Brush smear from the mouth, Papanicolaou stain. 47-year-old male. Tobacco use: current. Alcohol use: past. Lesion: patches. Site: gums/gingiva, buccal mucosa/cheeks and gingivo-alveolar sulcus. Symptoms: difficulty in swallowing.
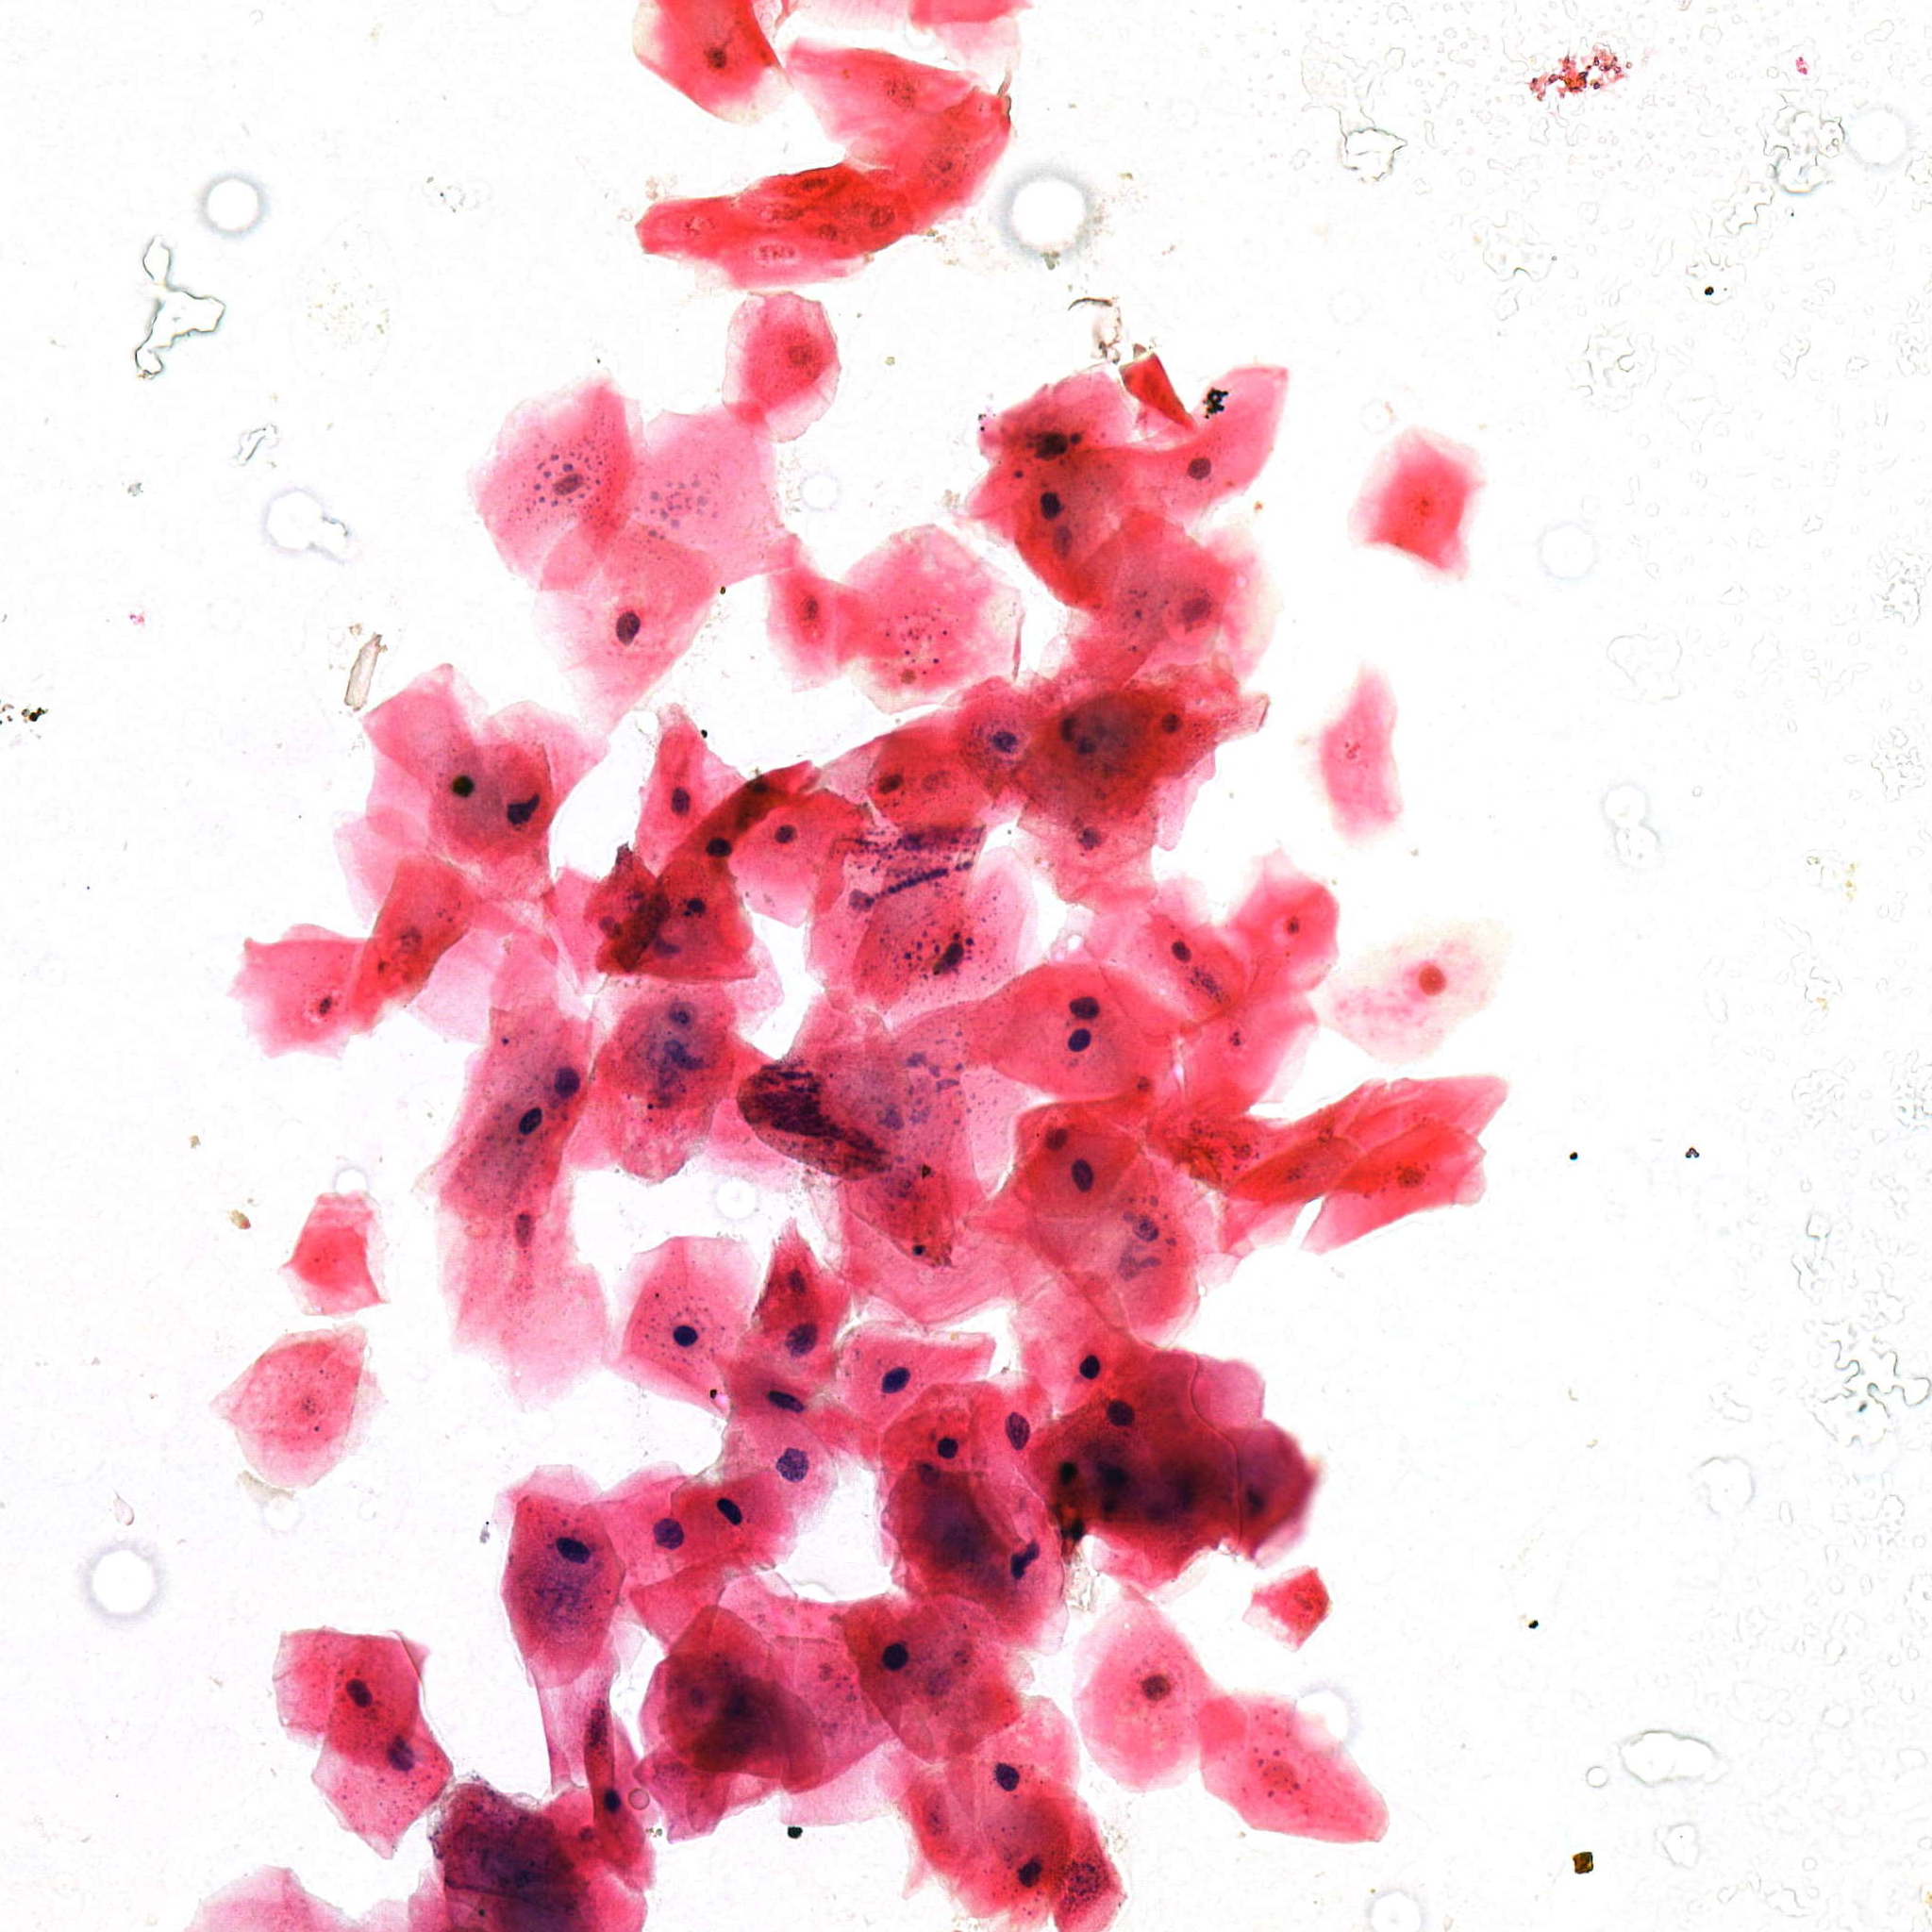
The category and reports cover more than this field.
The sample was graded category I on a scale from I to IV: normal or benign squamous epithelial cells, no cytological atypia.
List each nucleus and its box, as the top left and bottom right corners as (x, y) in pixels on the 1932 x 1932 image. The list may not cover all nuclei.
Nuclei: (704, 47), (727, 69); (1041, 433), (1066, 457); (1187, 458), (1211, 480); (1039, 491), (1062, 519); (614, 609), (641, 644); (1160, 712), (1182, 733); (991, 731), (1016, 752); (449, 774), (475, 797); (670, 786), (691, 816); (774, 824), (796, 843); (1078, 826), (1107, 850); (706, 837), (732, 857); (685, 897), (706, 915); (1171, 940), (1191, 961); (1069, 995), (1100, 1020); (1067, 1027), (1091, 1051); (554, 1067), (581, 1098); (518, 1108), (543, 1135); (1045, 1127), (1069, 1151); (1071, 1158), (1095, 1192); (673, 1324), (699, 1347); (786, 1323), (819, 1357); (1078, 1353), (1101, 1379); (881, 1366), (910, 1394); (1106, 1400), (1135, 1426); (1006, 1412), (1029, 1448); (937, 1436), (958, 1458); (775, 1447), (809, 1483); (1101, 1464), (1126, 1491); (715, 1497), (742, 1525); (653, 1517), (684, 1549); (555, 1536), (591, 1563); (1010, 1540), (1040, 1578); (881, 1642), (909, 1671); (1140, 1673), (1173, 1702); (343, 1678), (373, 1707); (387, 1735), (416, 1771); (992, 1762), (1020, 1791); (602, 1789), (622, 1814); (1021, 1861), (1041, 1885)
Original report on the patient: Normal.
Later read of this slide: NILM.